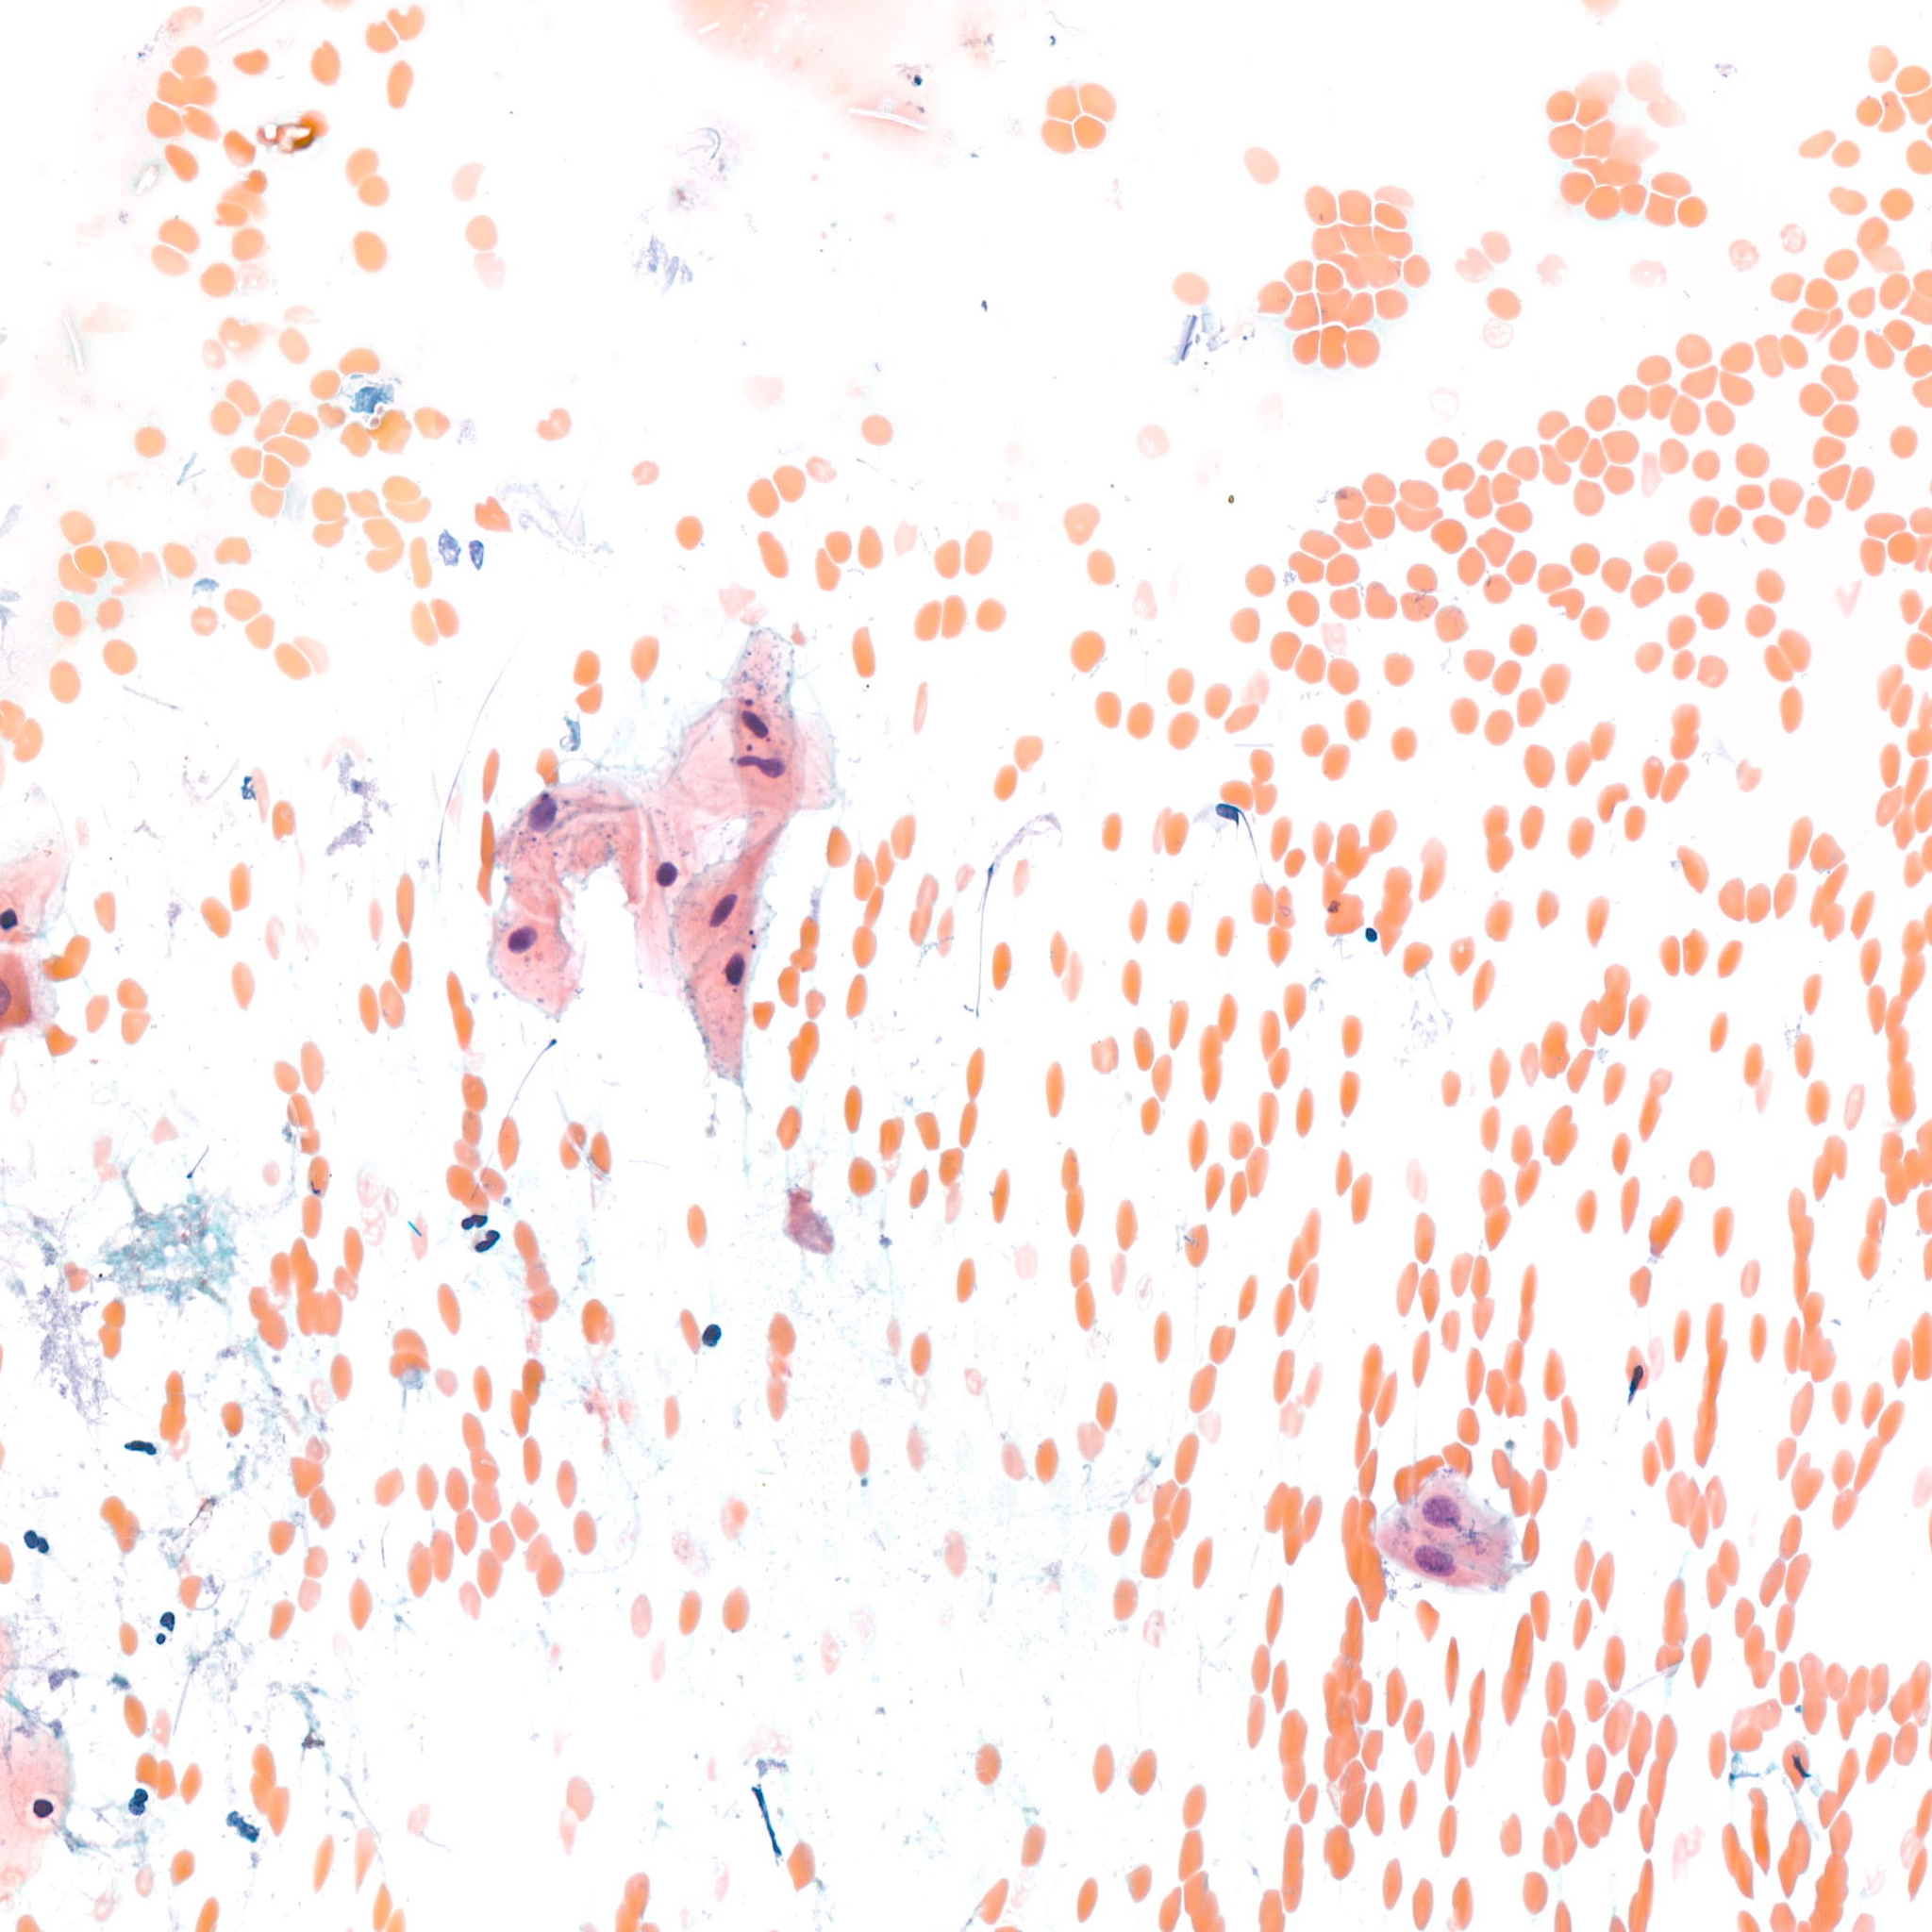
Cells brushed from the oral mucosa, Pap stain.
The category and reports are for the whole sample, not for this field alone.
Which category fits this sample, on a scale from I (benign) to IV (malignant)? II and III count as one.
Category II or III: changes from mild to suspicious, short of a definite malignant diagnosis.
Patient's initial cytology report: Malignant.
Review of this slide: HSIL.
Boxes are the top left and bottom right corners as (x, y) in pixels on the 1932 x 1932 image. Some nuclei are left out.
Nuclei: (740, 709), (769, 739); (756, 758), (785, 778); (528, 791), (557, 831); (655, 861), (678, 887); (709, 893), (737, 926); (0, 909), (18, 930); (507, 925), (538, 953); (724, 955), (745, 985); (1423, 1495), (1459, 1525); (1414, 1545), (1455, 1575); (32, 1798), (54, 1818)